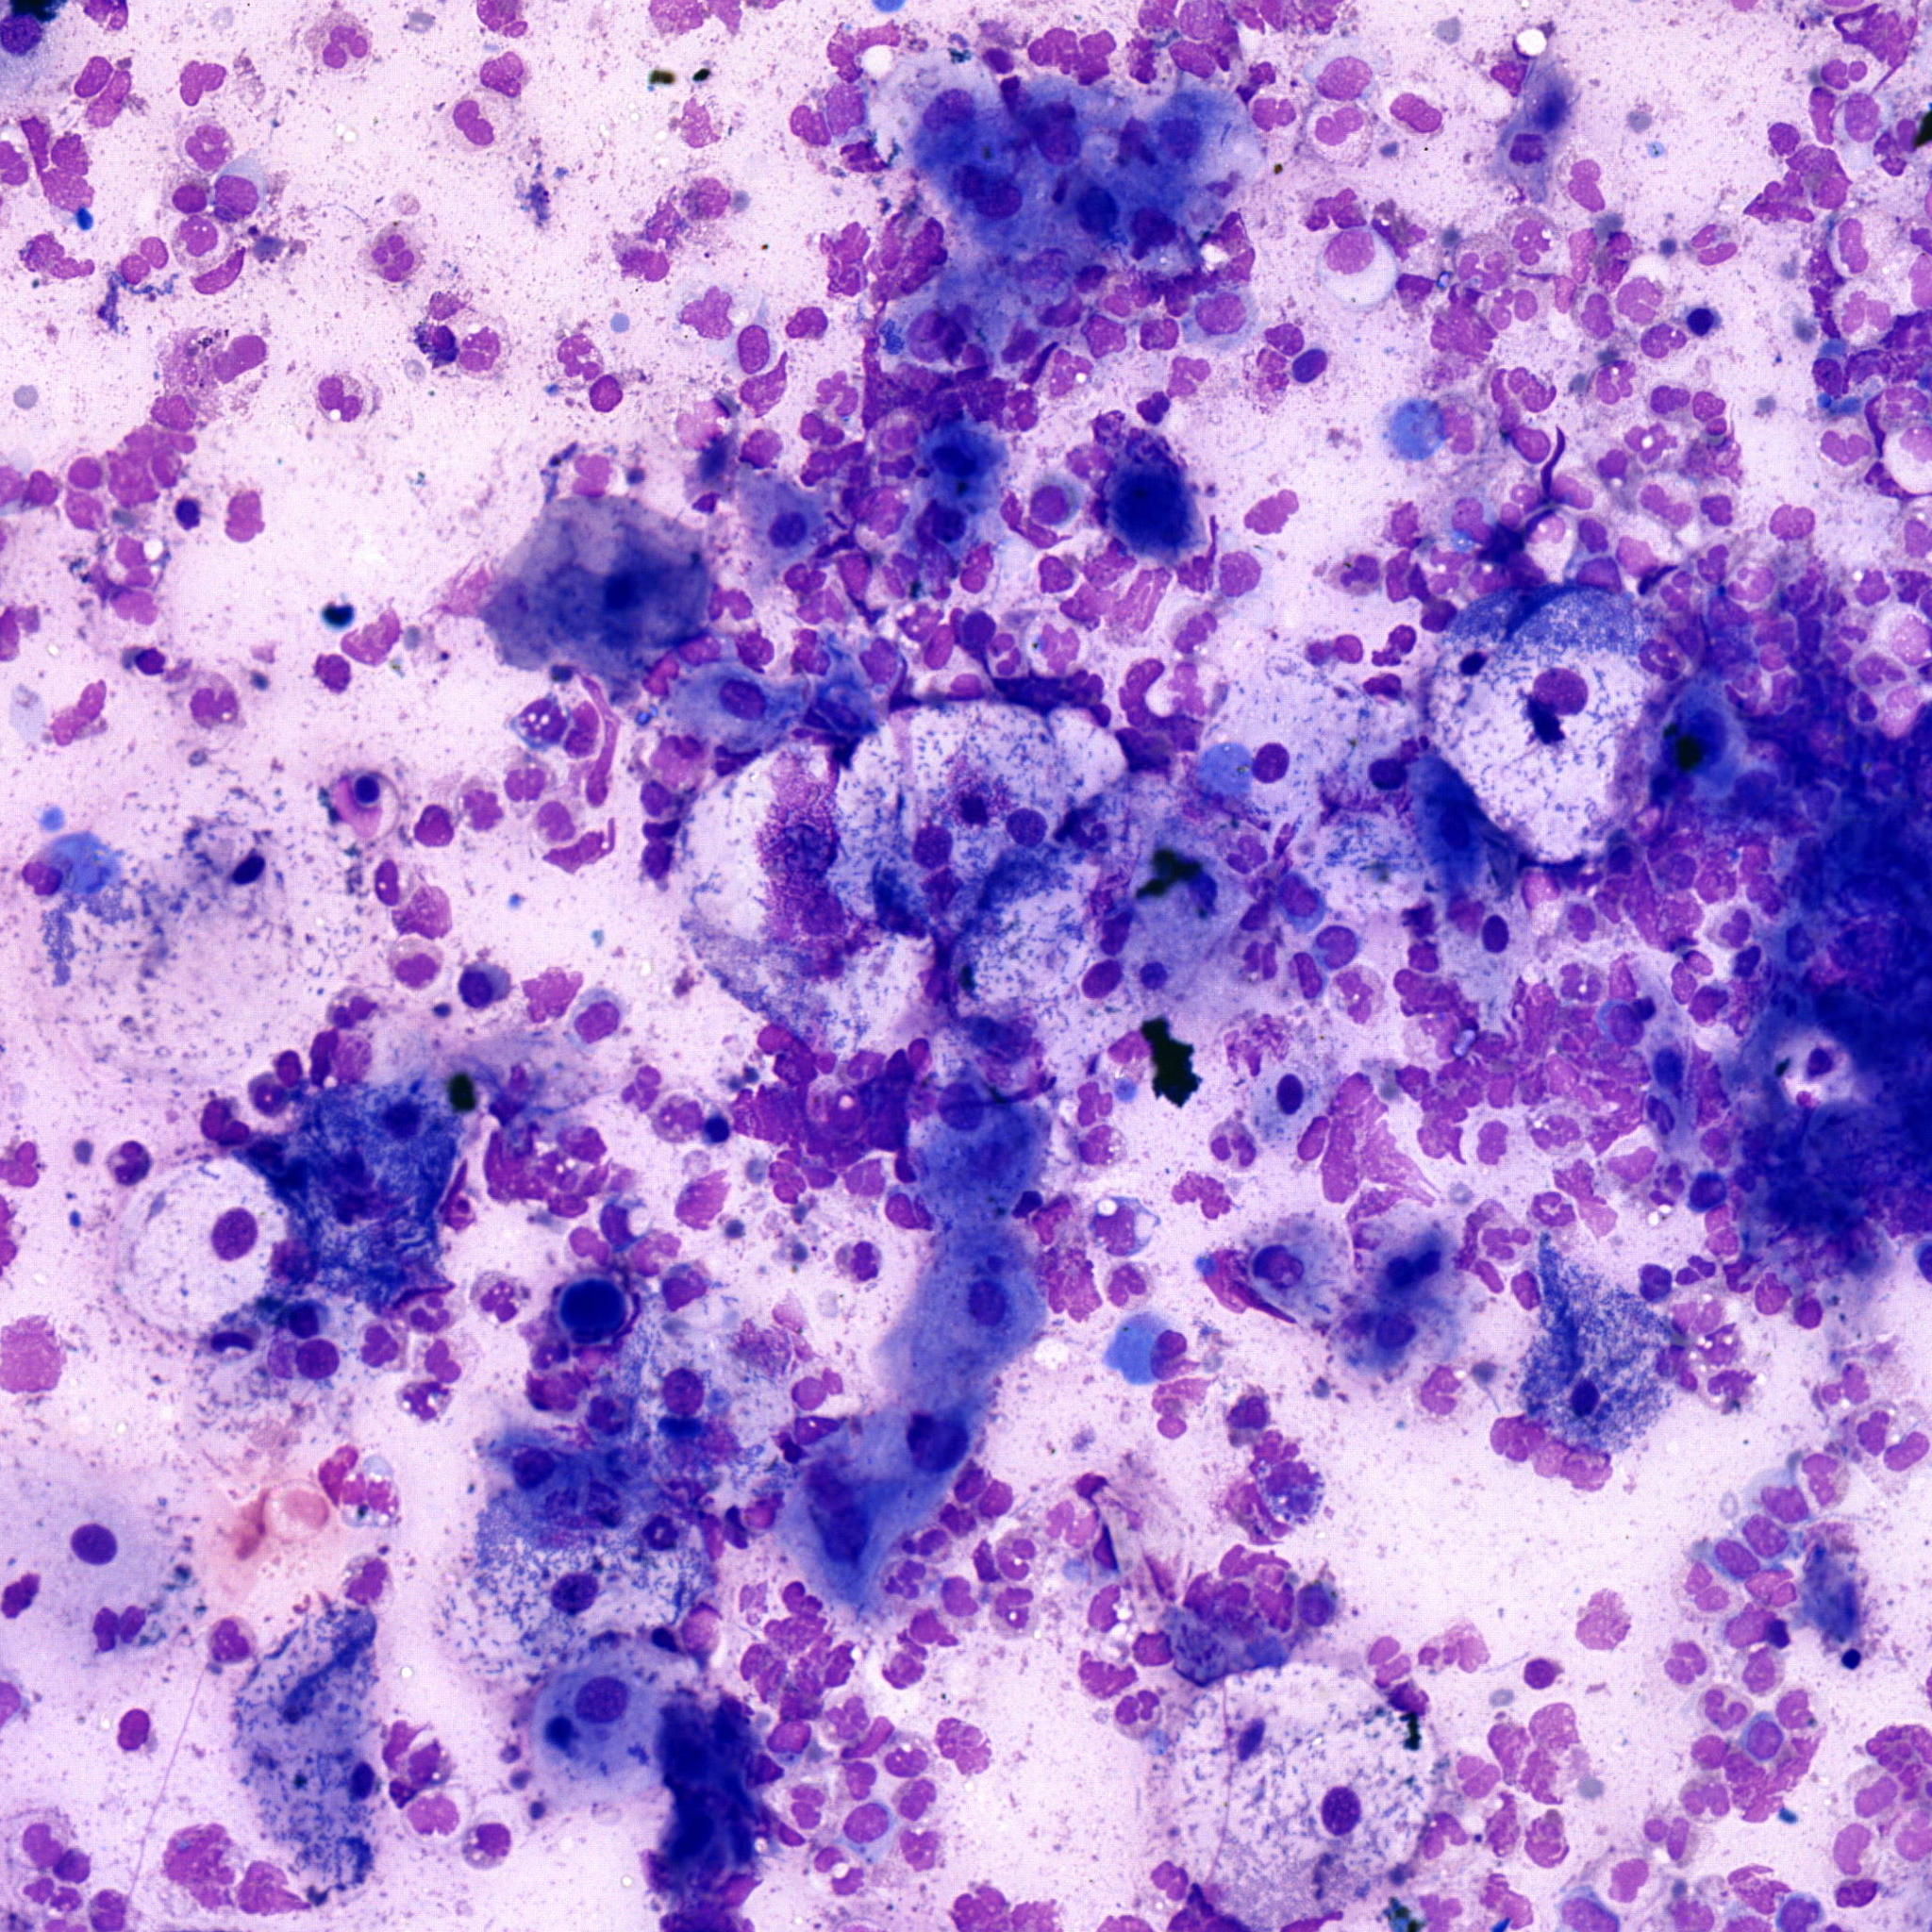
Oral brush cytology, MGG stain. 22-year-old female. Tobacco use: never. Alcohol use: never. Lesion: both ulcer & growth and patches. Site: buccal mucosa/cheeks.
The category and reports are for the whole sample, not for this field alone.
The sample was graded category II or III on a scale from I to IV: changes from mild to suspicious, short of a definite malignant diagnosis.
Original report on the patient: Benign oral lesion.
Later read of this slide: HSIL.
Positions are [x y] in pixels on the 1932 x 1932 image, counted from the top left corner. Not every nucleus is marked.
Nuclei: [1180 137]; [991 193]; [1098 210]; [955 460]; [945 520]; [788 529]; [622 594]; [1560 691]; [743 698]; [1387 773]; [1115 933]; [958 1107]; [235 1233]; [988 1302]; [319 1359]; [937 1441]; [845 1538]; [575 1594]; [600 1699]; [1341 1810]